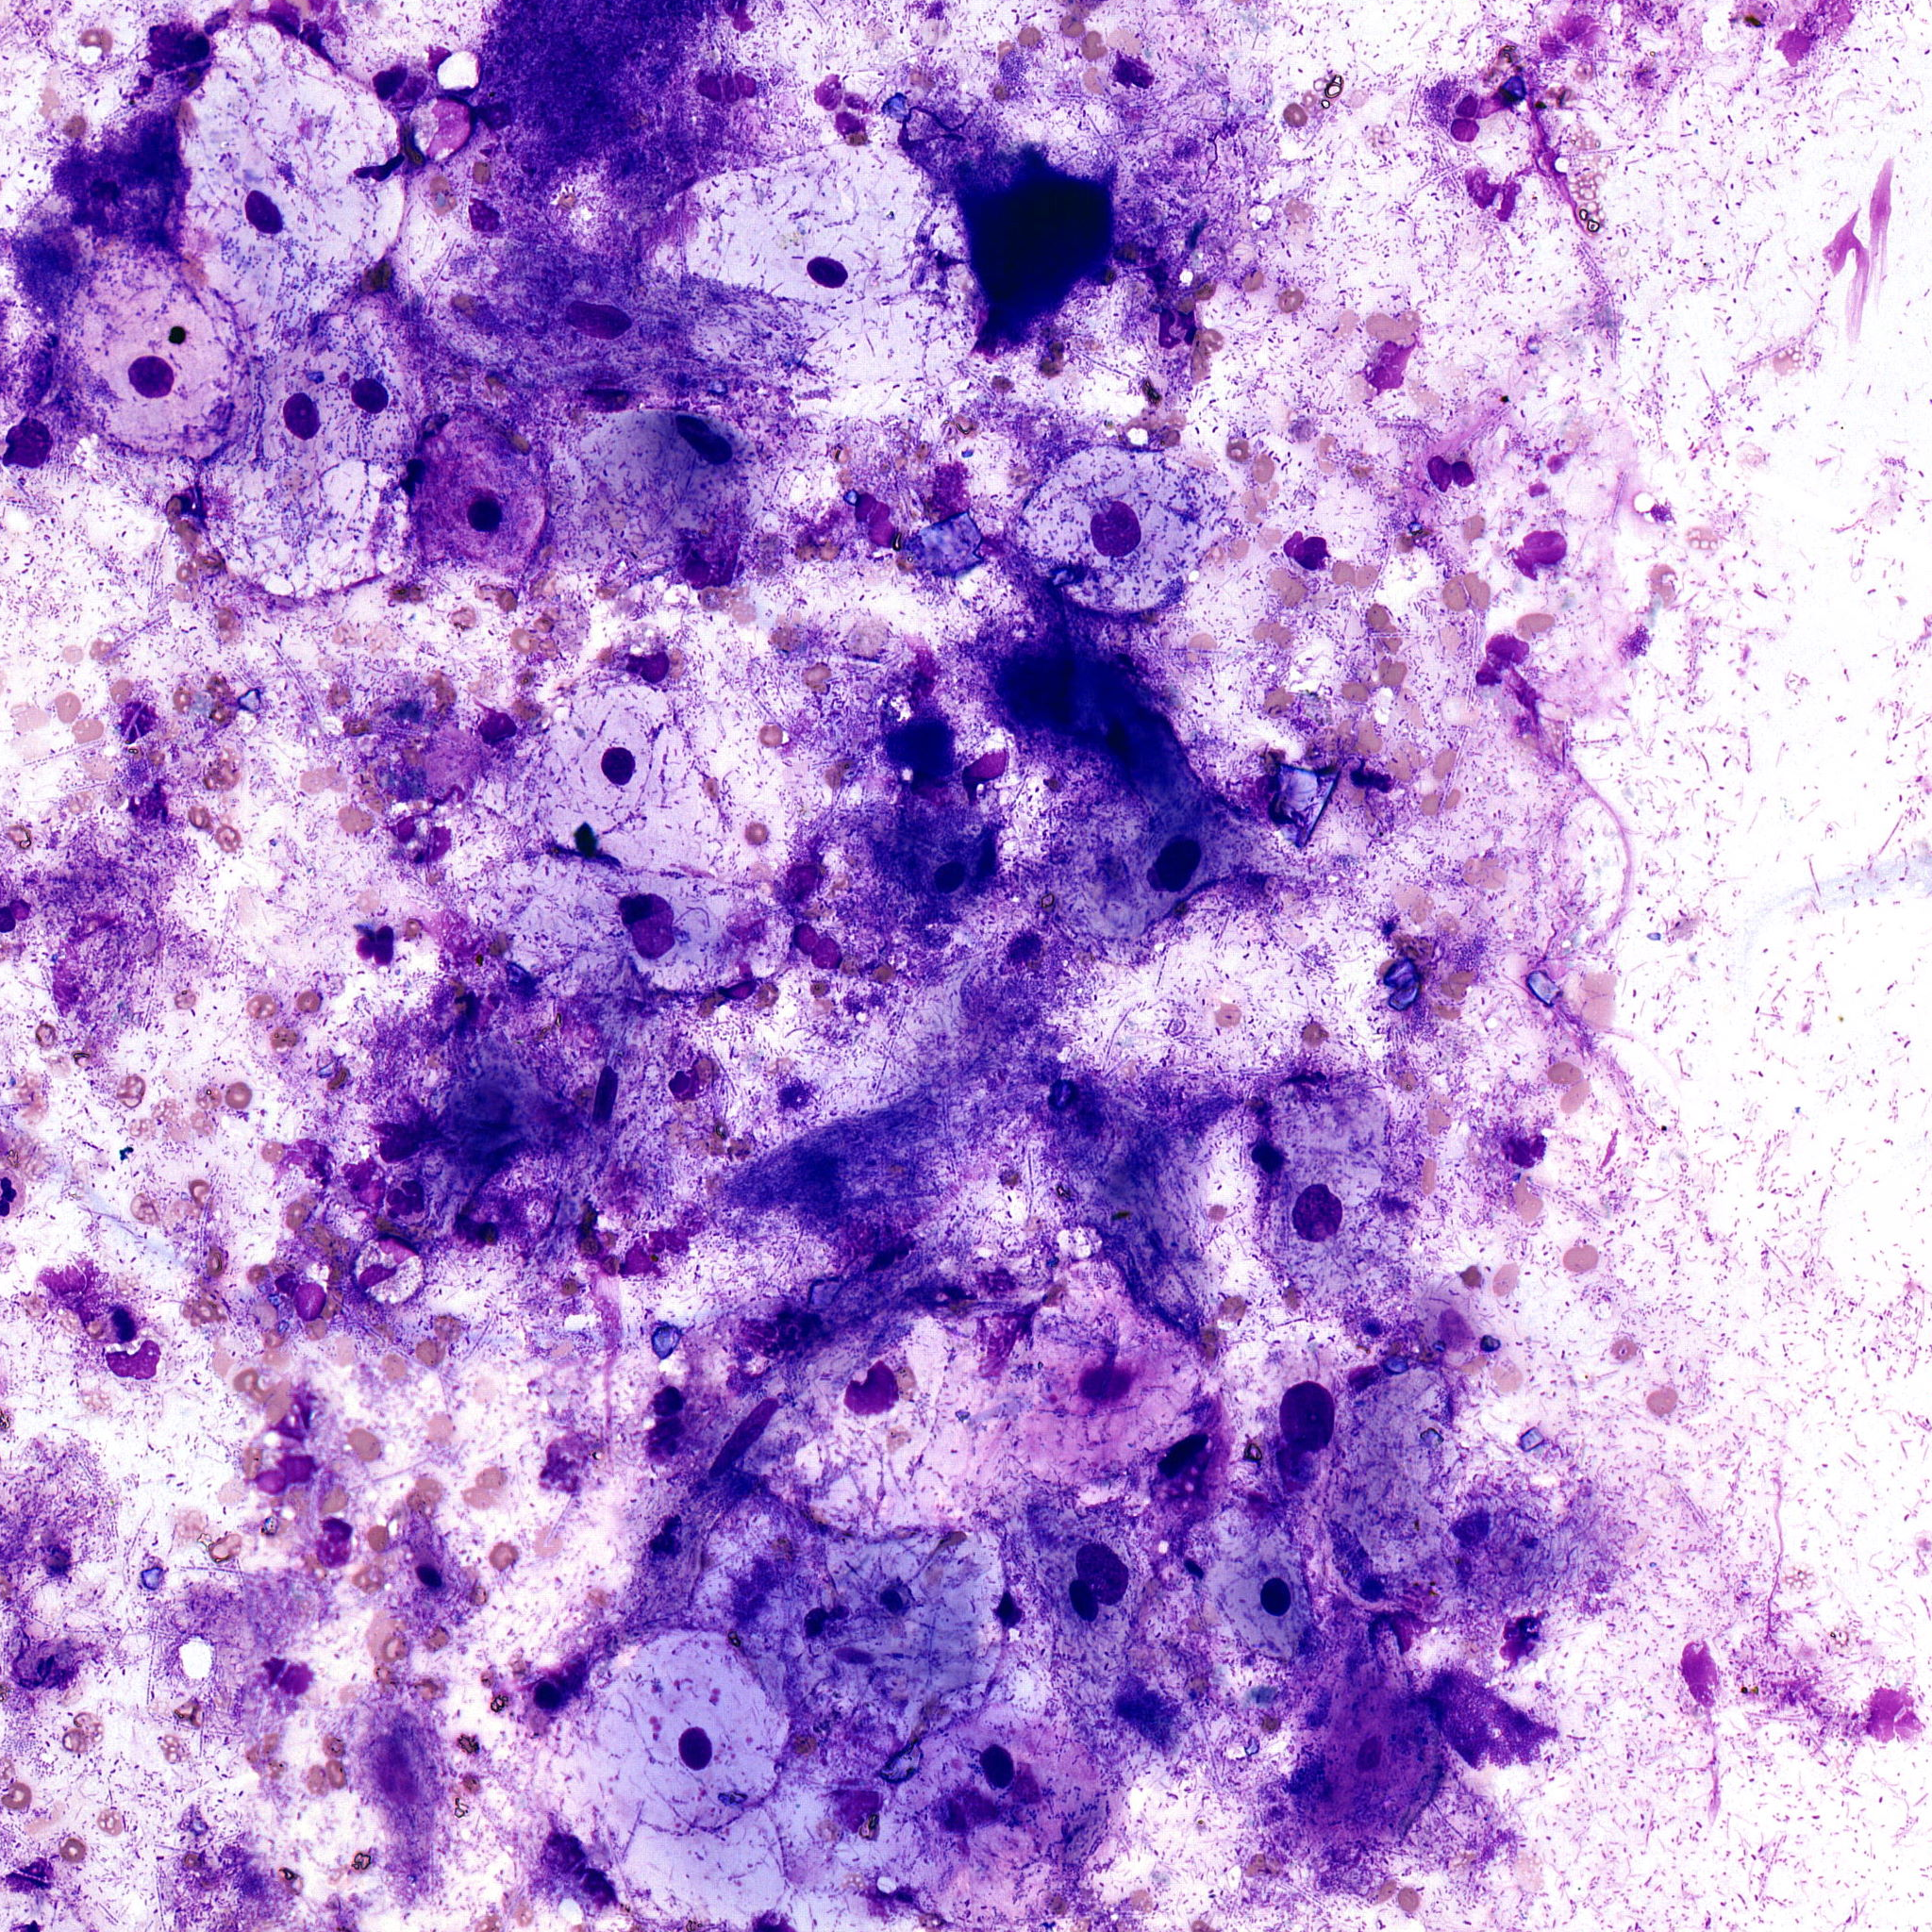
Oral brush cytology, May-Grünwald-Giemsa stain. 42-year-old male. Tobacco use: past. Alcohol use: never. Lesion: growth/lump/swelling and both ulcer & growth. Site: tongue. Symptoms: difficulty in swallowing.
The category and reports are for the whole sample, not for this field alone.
Sample category IV (scale I to IV): malignant cells.
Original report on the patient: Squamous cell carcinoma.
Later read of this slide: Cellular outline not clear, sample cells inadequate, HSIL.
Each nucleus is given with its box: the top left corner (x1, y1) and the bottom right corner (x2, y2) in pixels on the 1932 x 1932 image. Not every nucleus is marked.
Nuclei: x1=244, y1=190, x2=283, y2=233; x1=806, y1=256, x2=847, y2=288; x1=567, y1=301, x2=630, y2=340; x1=127, y1=356, x2=174, y2=397; x1=350, y1=377, x2=388, y2=413; x1=282, y1=392, x2=321, y2=439; x1=675, y1=414, x2=732, y2=464; x1=466, y1=493, x2=502, y2=534; x1=1091, y1=500, x2=1141, y2=557; x1=601, y1=747, x2=634, y2=785; x1=1146, y1=835, x2=1200, y2=891; x1=935, y1=861, x2=964, y2=891; x1=618, y1=893, x2=675, y2=958; x1=1291, y1=1184, x2=1341, y2=1241; x1=1078, y1=1365, x2=1131, y2=1403; x1=1279, y1=1381, x2=1335, y2=1452; x1=1076, y1=1542, x2=1127, y2=1605; x1=1260, y1=1577, x2=1290, y2=1615; x1=1069, y1=1578, x2=1099, y2=1621; x1=678, y1=1726, x2=711, y2=1770; x1=1356, y1=1739, x2=1379, y2=1771; x1=978, y1=1743, x2=1014, y2=1789